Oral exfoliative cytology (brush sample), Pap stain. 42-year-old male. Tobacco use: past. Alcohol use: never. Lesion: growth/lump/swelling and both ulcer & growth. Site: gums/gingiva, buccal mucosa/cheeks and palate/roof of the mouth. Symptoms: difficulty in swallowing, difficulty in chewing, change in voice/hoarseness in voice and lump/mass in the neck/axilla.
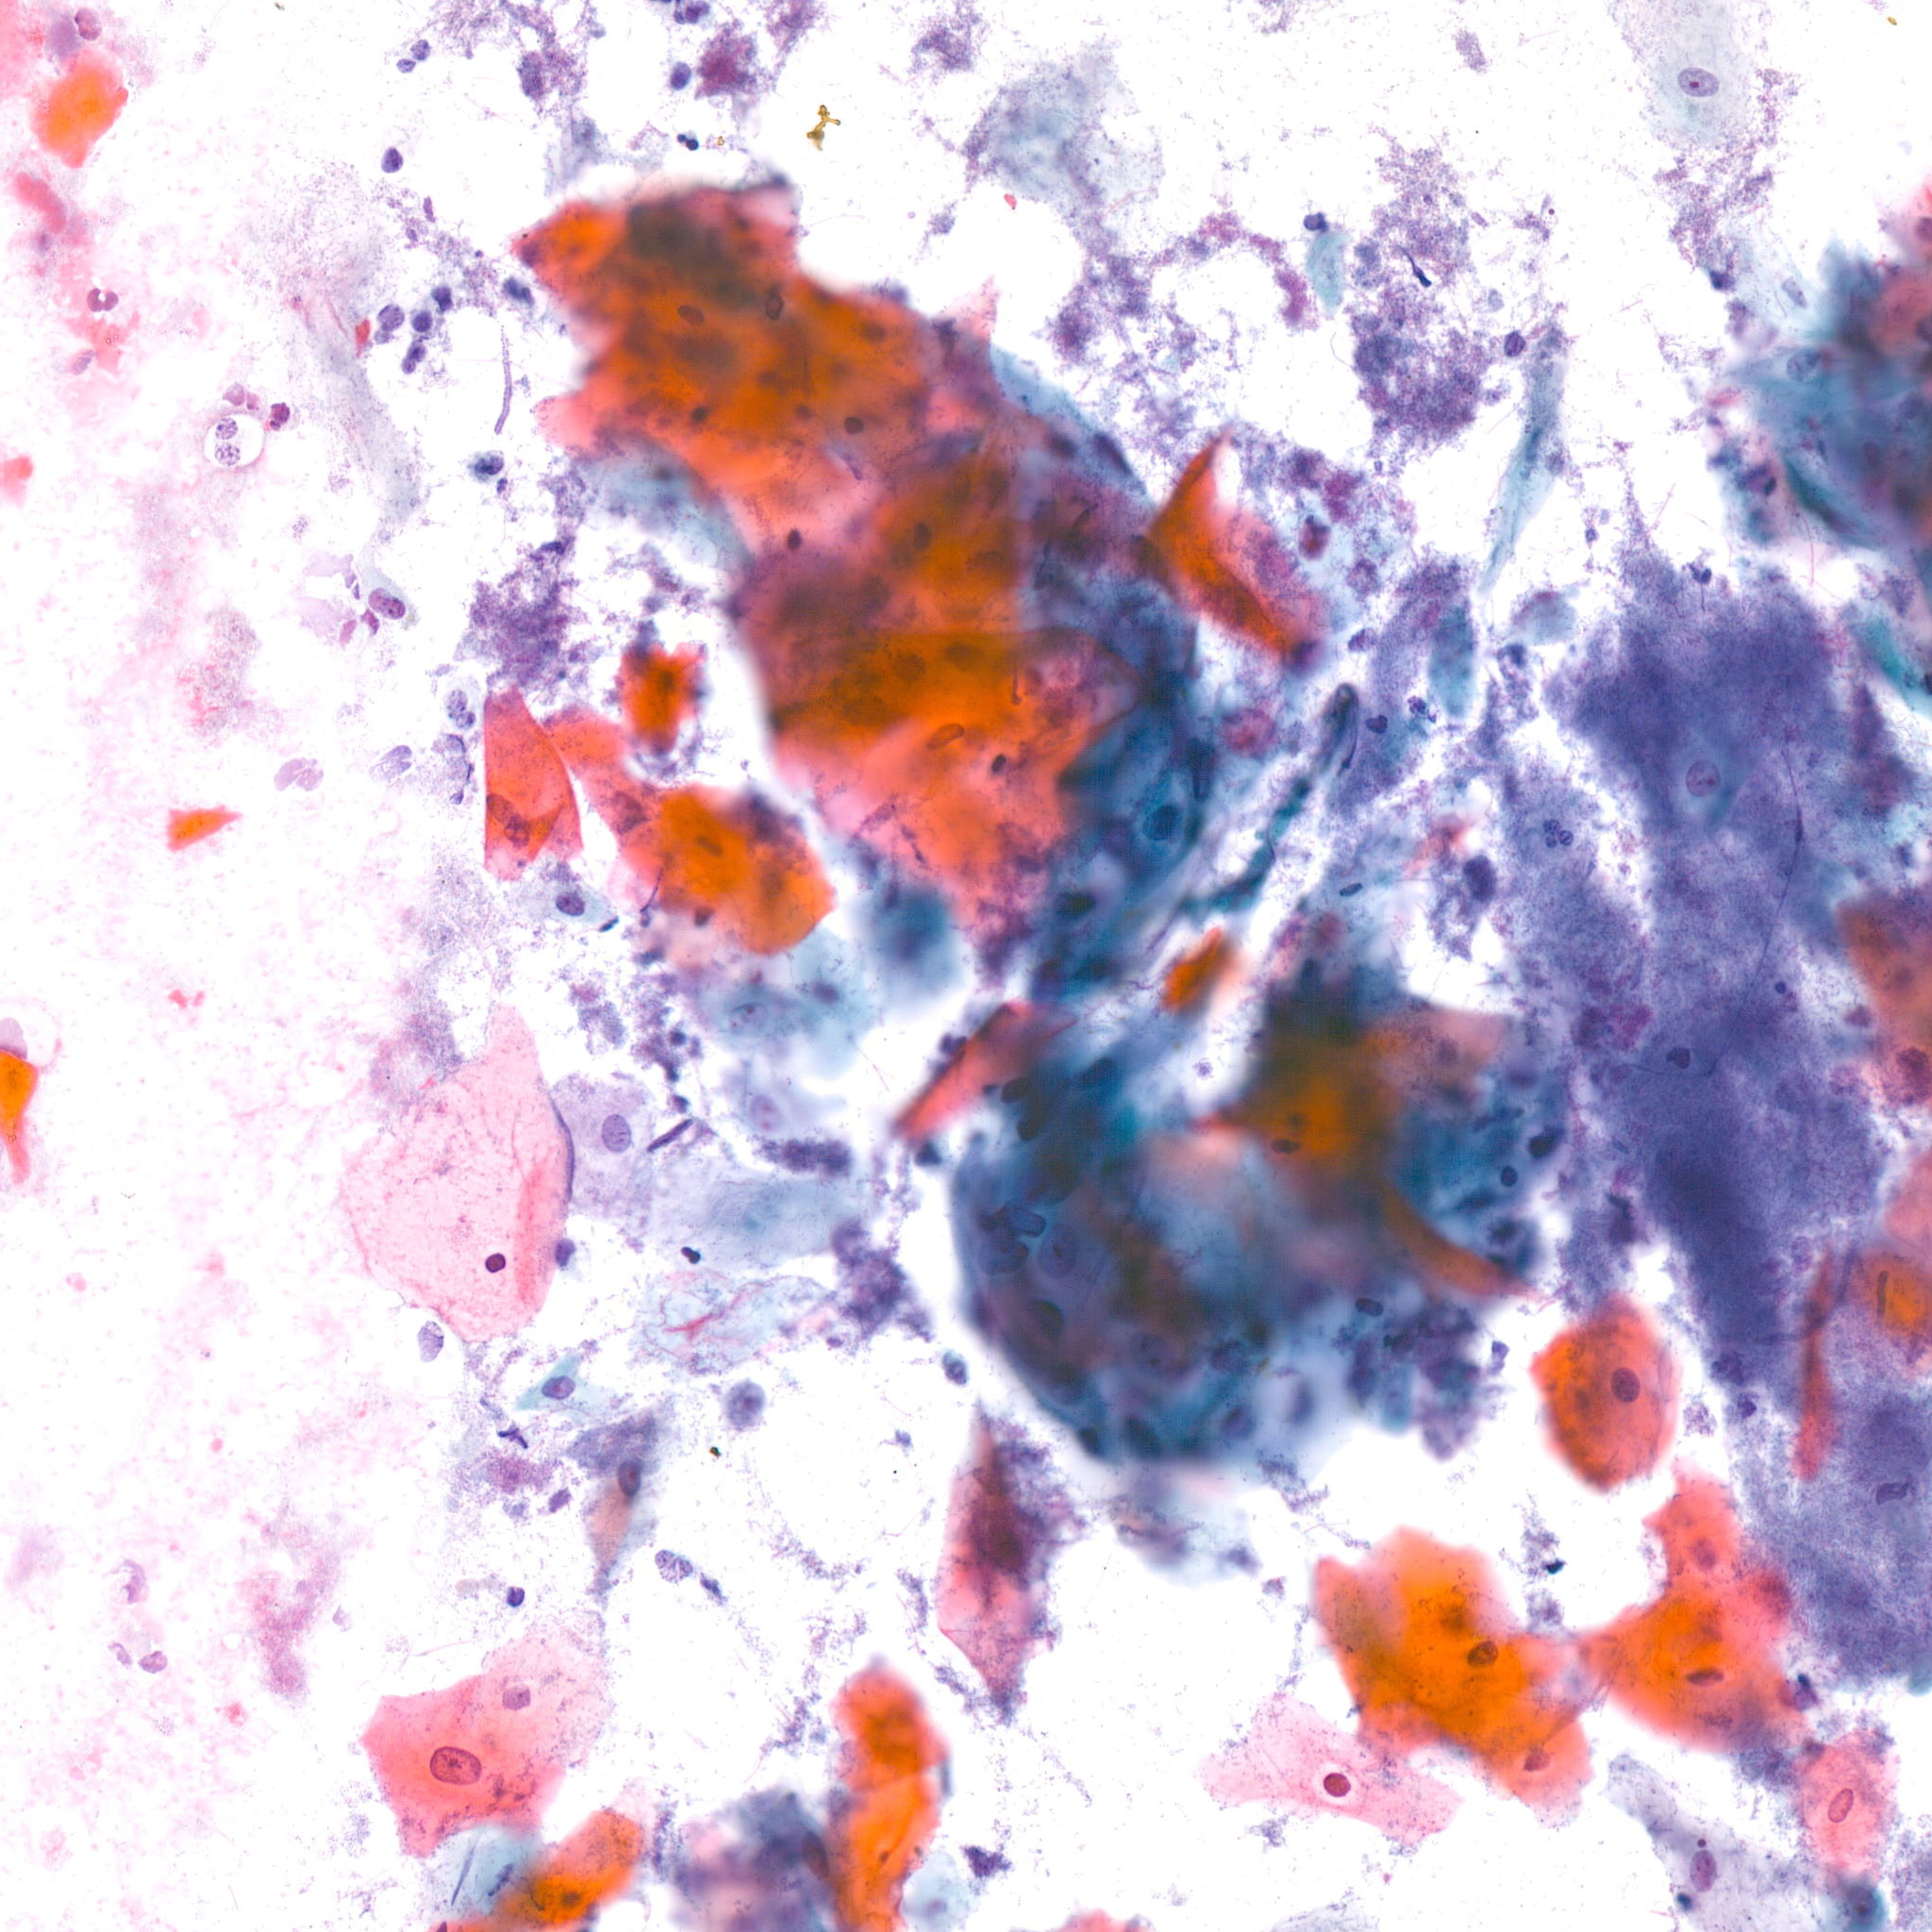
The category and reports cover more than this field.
Sample category II or III (scale I to IV): mild changes up to atypical or suspicious cells, not definitely malignant.
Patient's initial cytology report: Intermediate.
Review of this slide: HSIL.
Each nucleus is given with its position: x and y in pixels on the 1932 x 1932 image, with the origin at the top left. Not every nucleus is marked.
Nuclei: x=1698, y=82; x=1923, y=231; x=774, y=302; x=691, y=315; x=700, y=414; x=1062, y=446; x=922, y=535; x=1315, y=537; x=957, y=657; x=853, y=716; x=946, y=736; x=1702, y=779; x=500, y=809; x=1159, y=822; x=518, y=830; x=709, y=845; x=773, y=883; x=570, y=903; x=1074, y=907; x=703, y=916; x=824, y=992; x=1859, y=1016; x=1679, y=1057; x=1015, y=1090; x=616, y=1133; x=1285, y=1146; x=1509, y=1176; x=1015, y=1221; x=1058, y=1249; x=1006, y=1254; x=495, y=1263; x=1369, y=1307; x=1045, y=1318; x=1625, y=1385; x=1064, y=1386; x=558, y=1387; x=1239, y=1421; x=1142, y=1439; x=629, y=1479; x=1894, y=1491; x=1704, y=1555; x=1482, y=1653; x=1706, y=1676; x=516, y=1698; x=1536, y=1758; x=455, y=1765; x=1337, y=1784; x=1840, y=1806; x=1704, y=1871